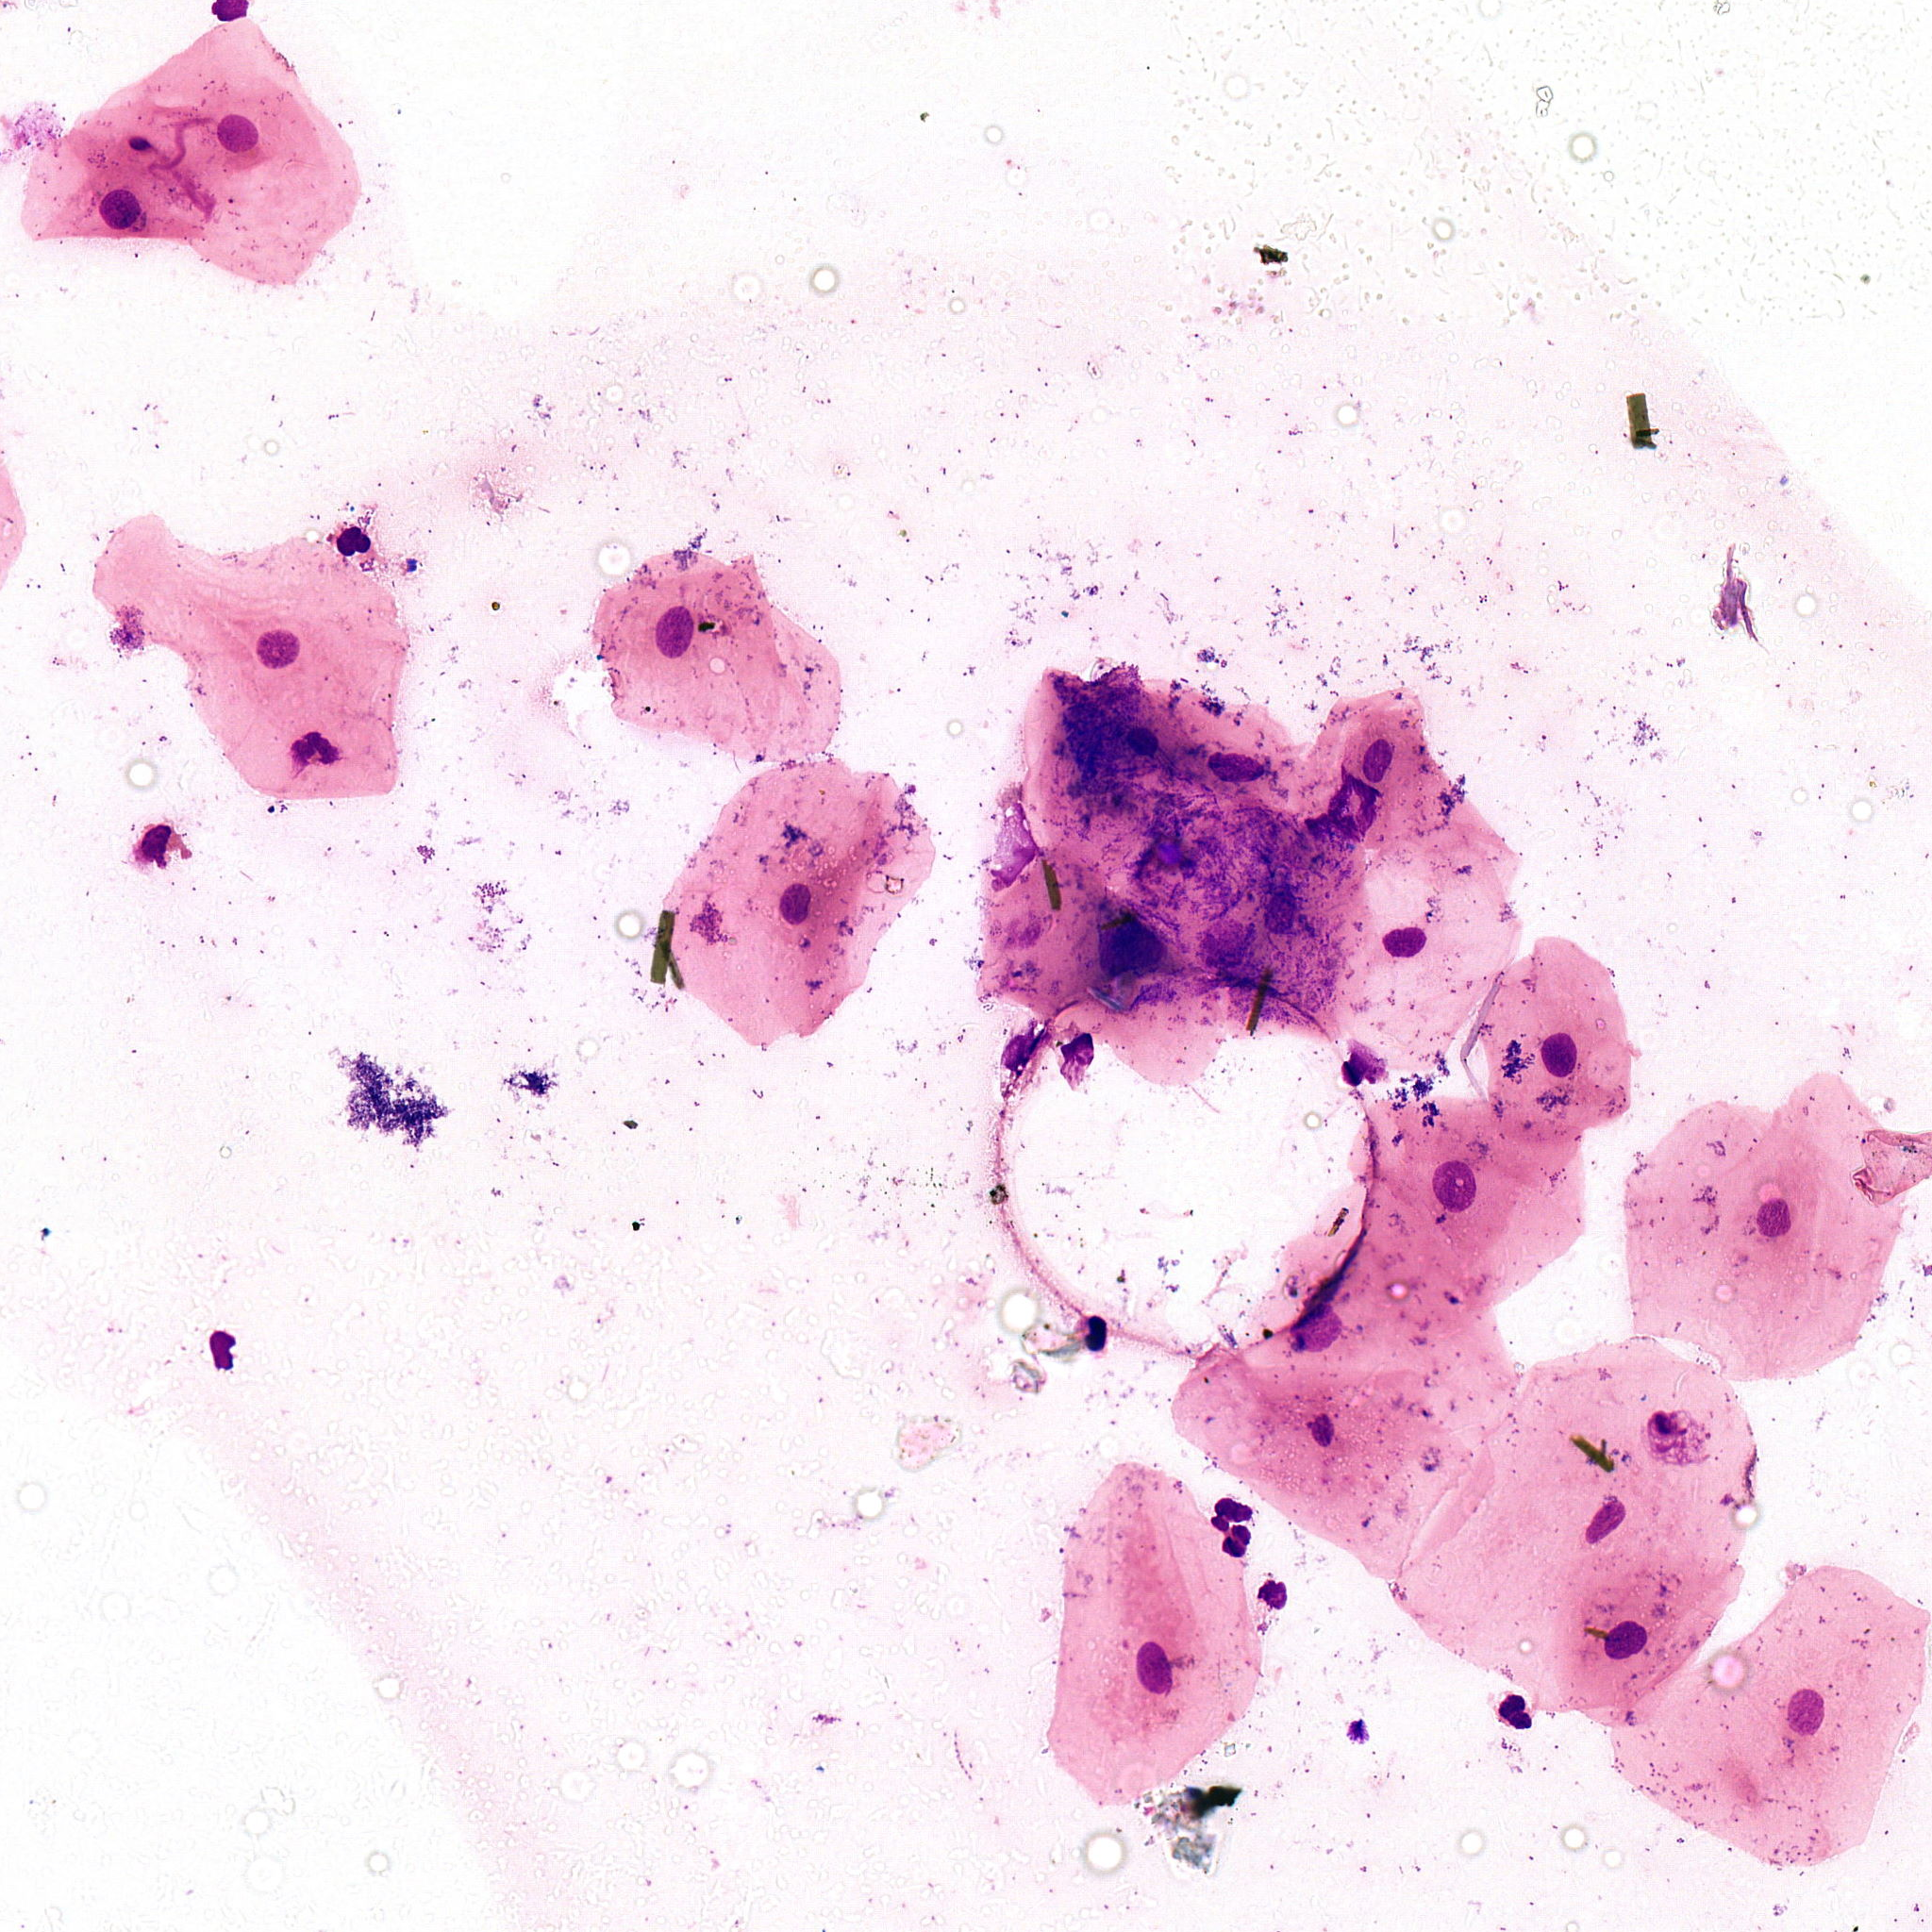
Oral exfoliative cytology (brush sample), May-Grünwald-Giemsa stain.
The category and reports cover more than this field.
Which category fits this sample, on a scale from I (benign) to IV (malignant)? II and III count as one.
Category I: normal or benign squamous epithelial cells, no cytological atypia.
Original report on the patient: Normal.
Later read of this slide: Inflammation.
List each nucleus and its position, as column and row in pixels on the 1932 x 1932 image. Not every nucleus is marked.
Nuclei: column 237, row 133; column 119, row 208; column 674, row 631; column 277, row 649; column 1142, row 742; column 1378, row 760; column 1237, row 767; column 794, row 903; column 1280, row 913; column 1403, row 941; column 1558, row 1055; column 1454, row 1186; column 1773, row 1217; column 1317, row 1331; column 1320, row 1430; column 1604, row 1521; column 1625, row 1640; column 1154, row 1667; column 1805, row 1711